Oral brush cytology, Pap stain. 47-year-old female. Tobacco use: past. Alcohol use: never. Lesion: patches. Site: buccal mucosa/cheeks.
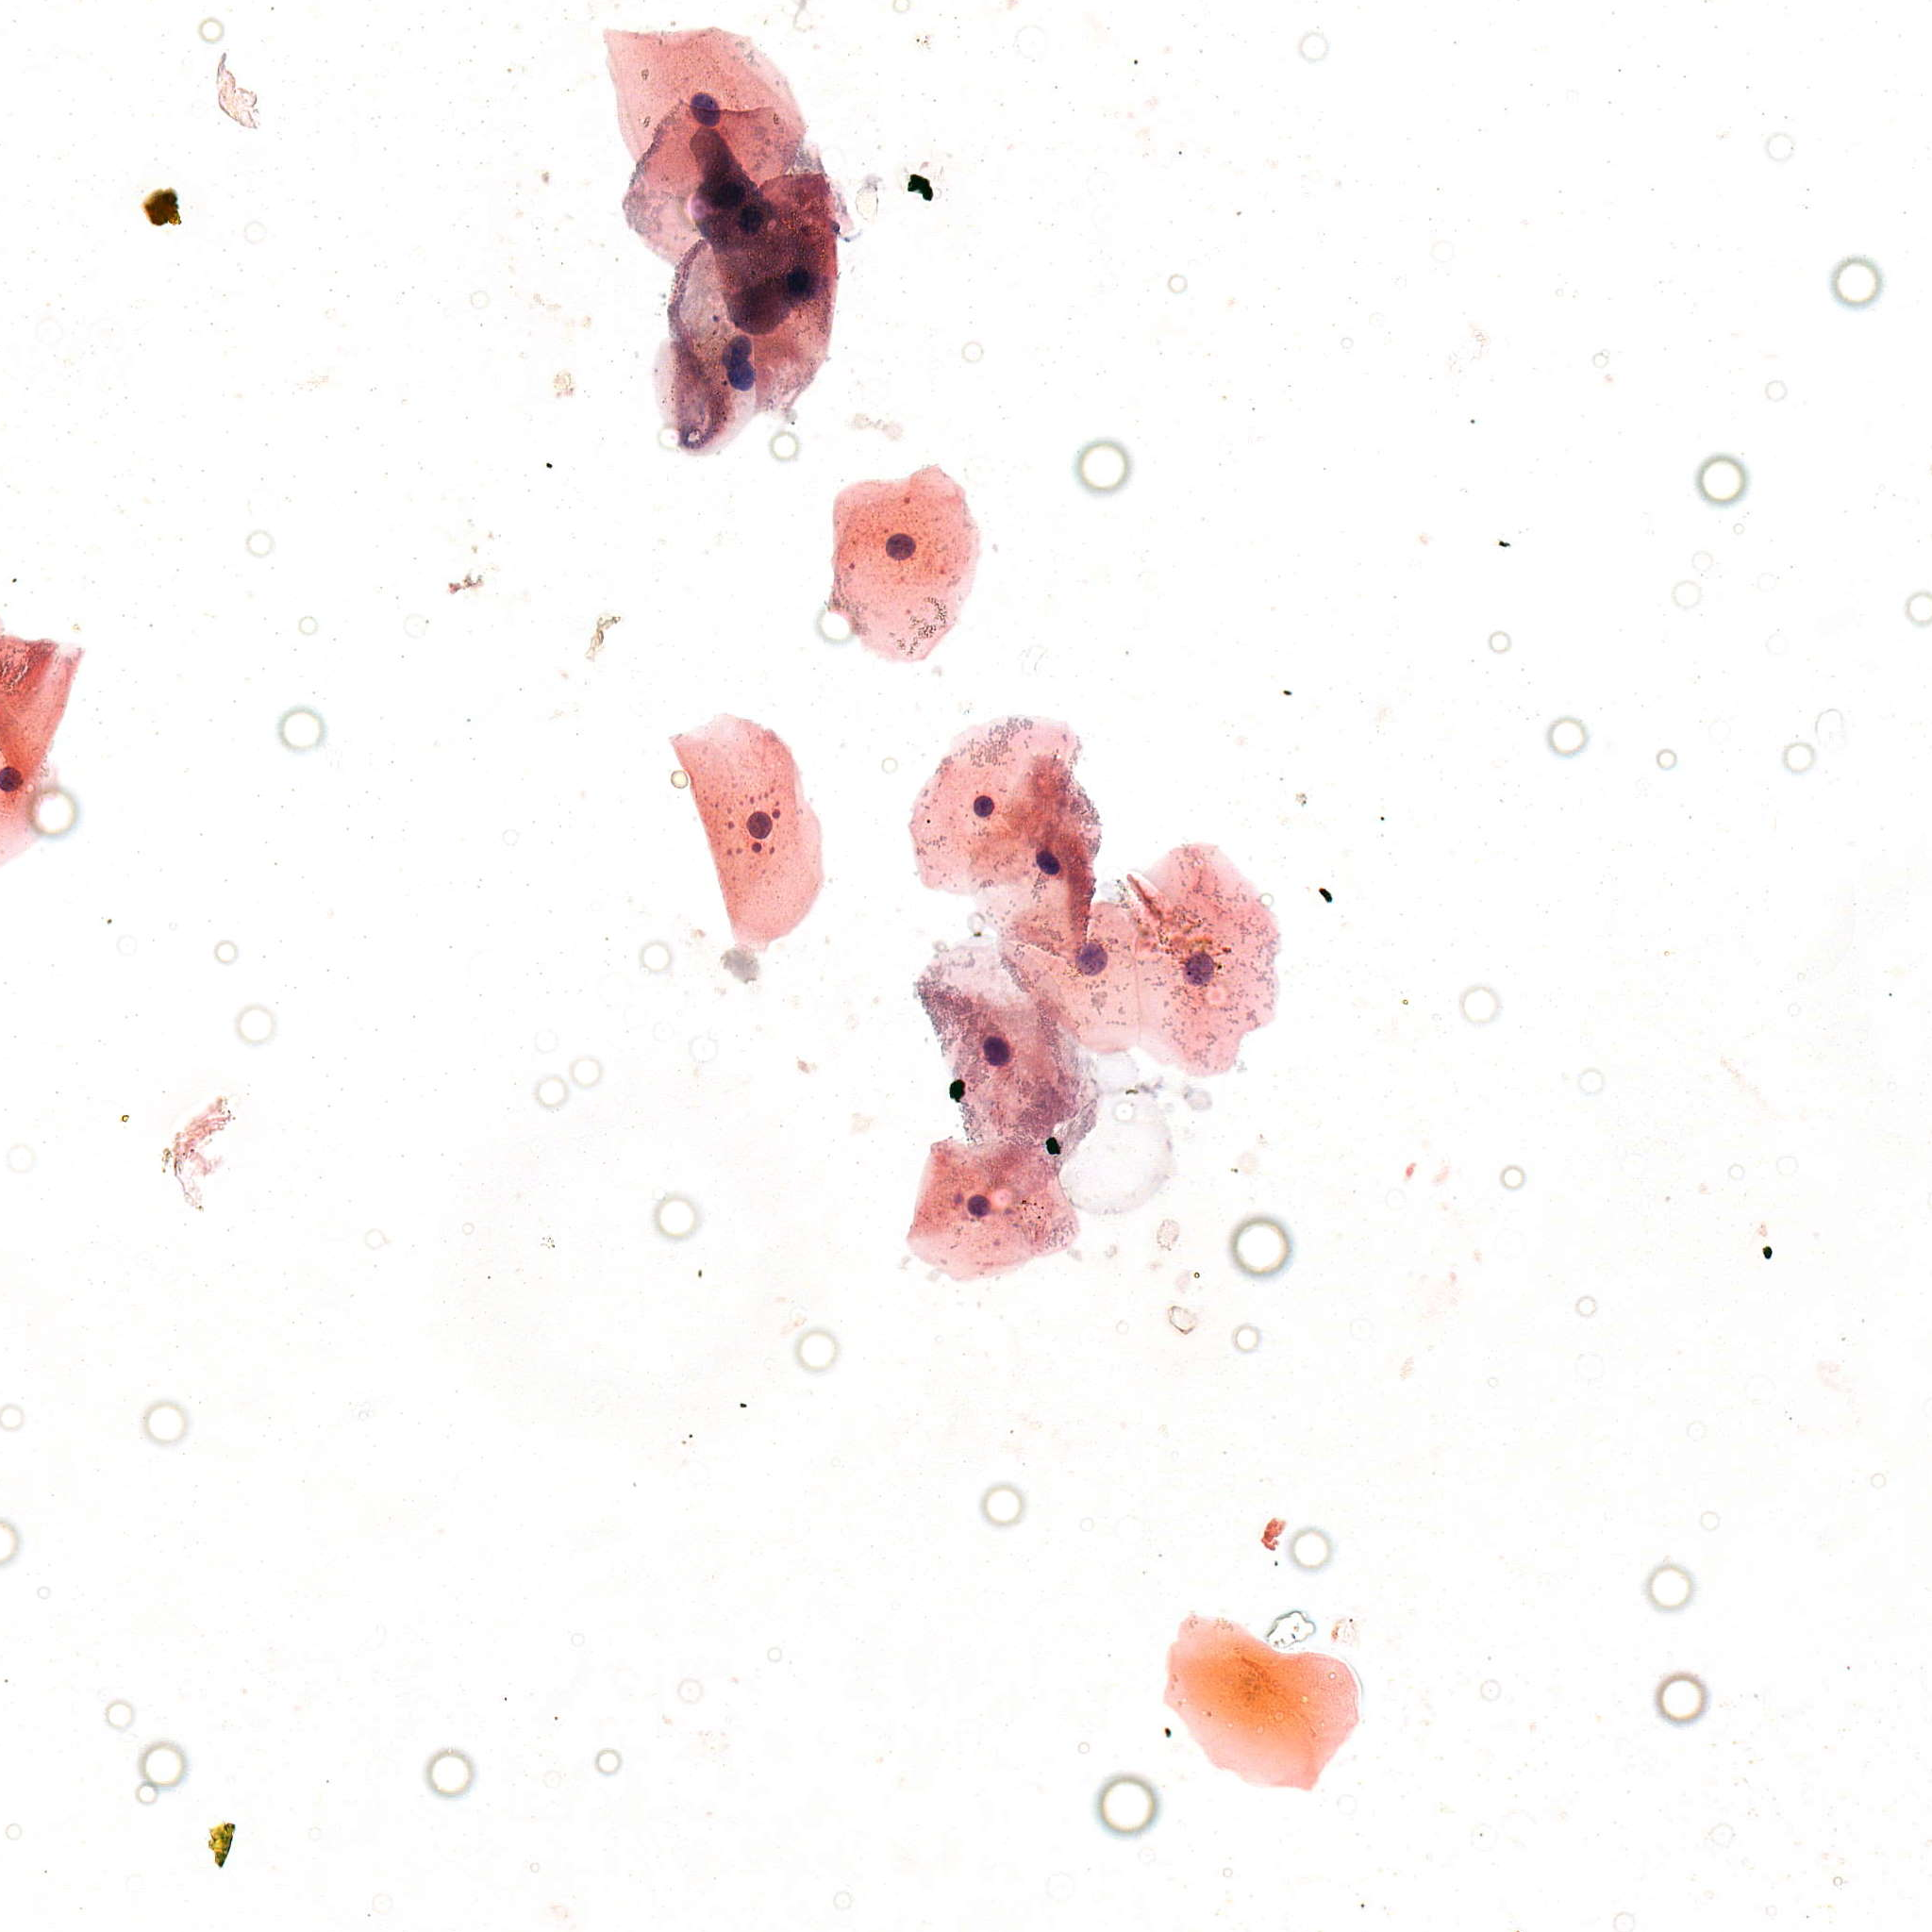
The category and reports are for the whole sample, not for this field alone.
Cytological category of the sample: I of IV, normal or benign squamous epithelial cells, no cytological atypia.
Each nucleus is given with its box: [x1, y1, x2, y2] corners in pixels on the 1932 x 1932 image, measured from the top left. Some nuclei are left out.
Nuclei: [688, 92, 720, 125]; [740, 206, 762, 232]; [727, 362, 755, 391]; [885, 533, 916, 561]; [973, 795, 993, 817]; [746, 811, 773, 839]; [1035, 849, 1060, 874]; [1075, 941, 1107, 975]; [1183, 952, 1216, 985]; [982, 1036, 1009, 1065]; [967, 1194, 990, 1218]
Patient's initial cytology report: Benign oral lesion.
Review of this slide: NILM.